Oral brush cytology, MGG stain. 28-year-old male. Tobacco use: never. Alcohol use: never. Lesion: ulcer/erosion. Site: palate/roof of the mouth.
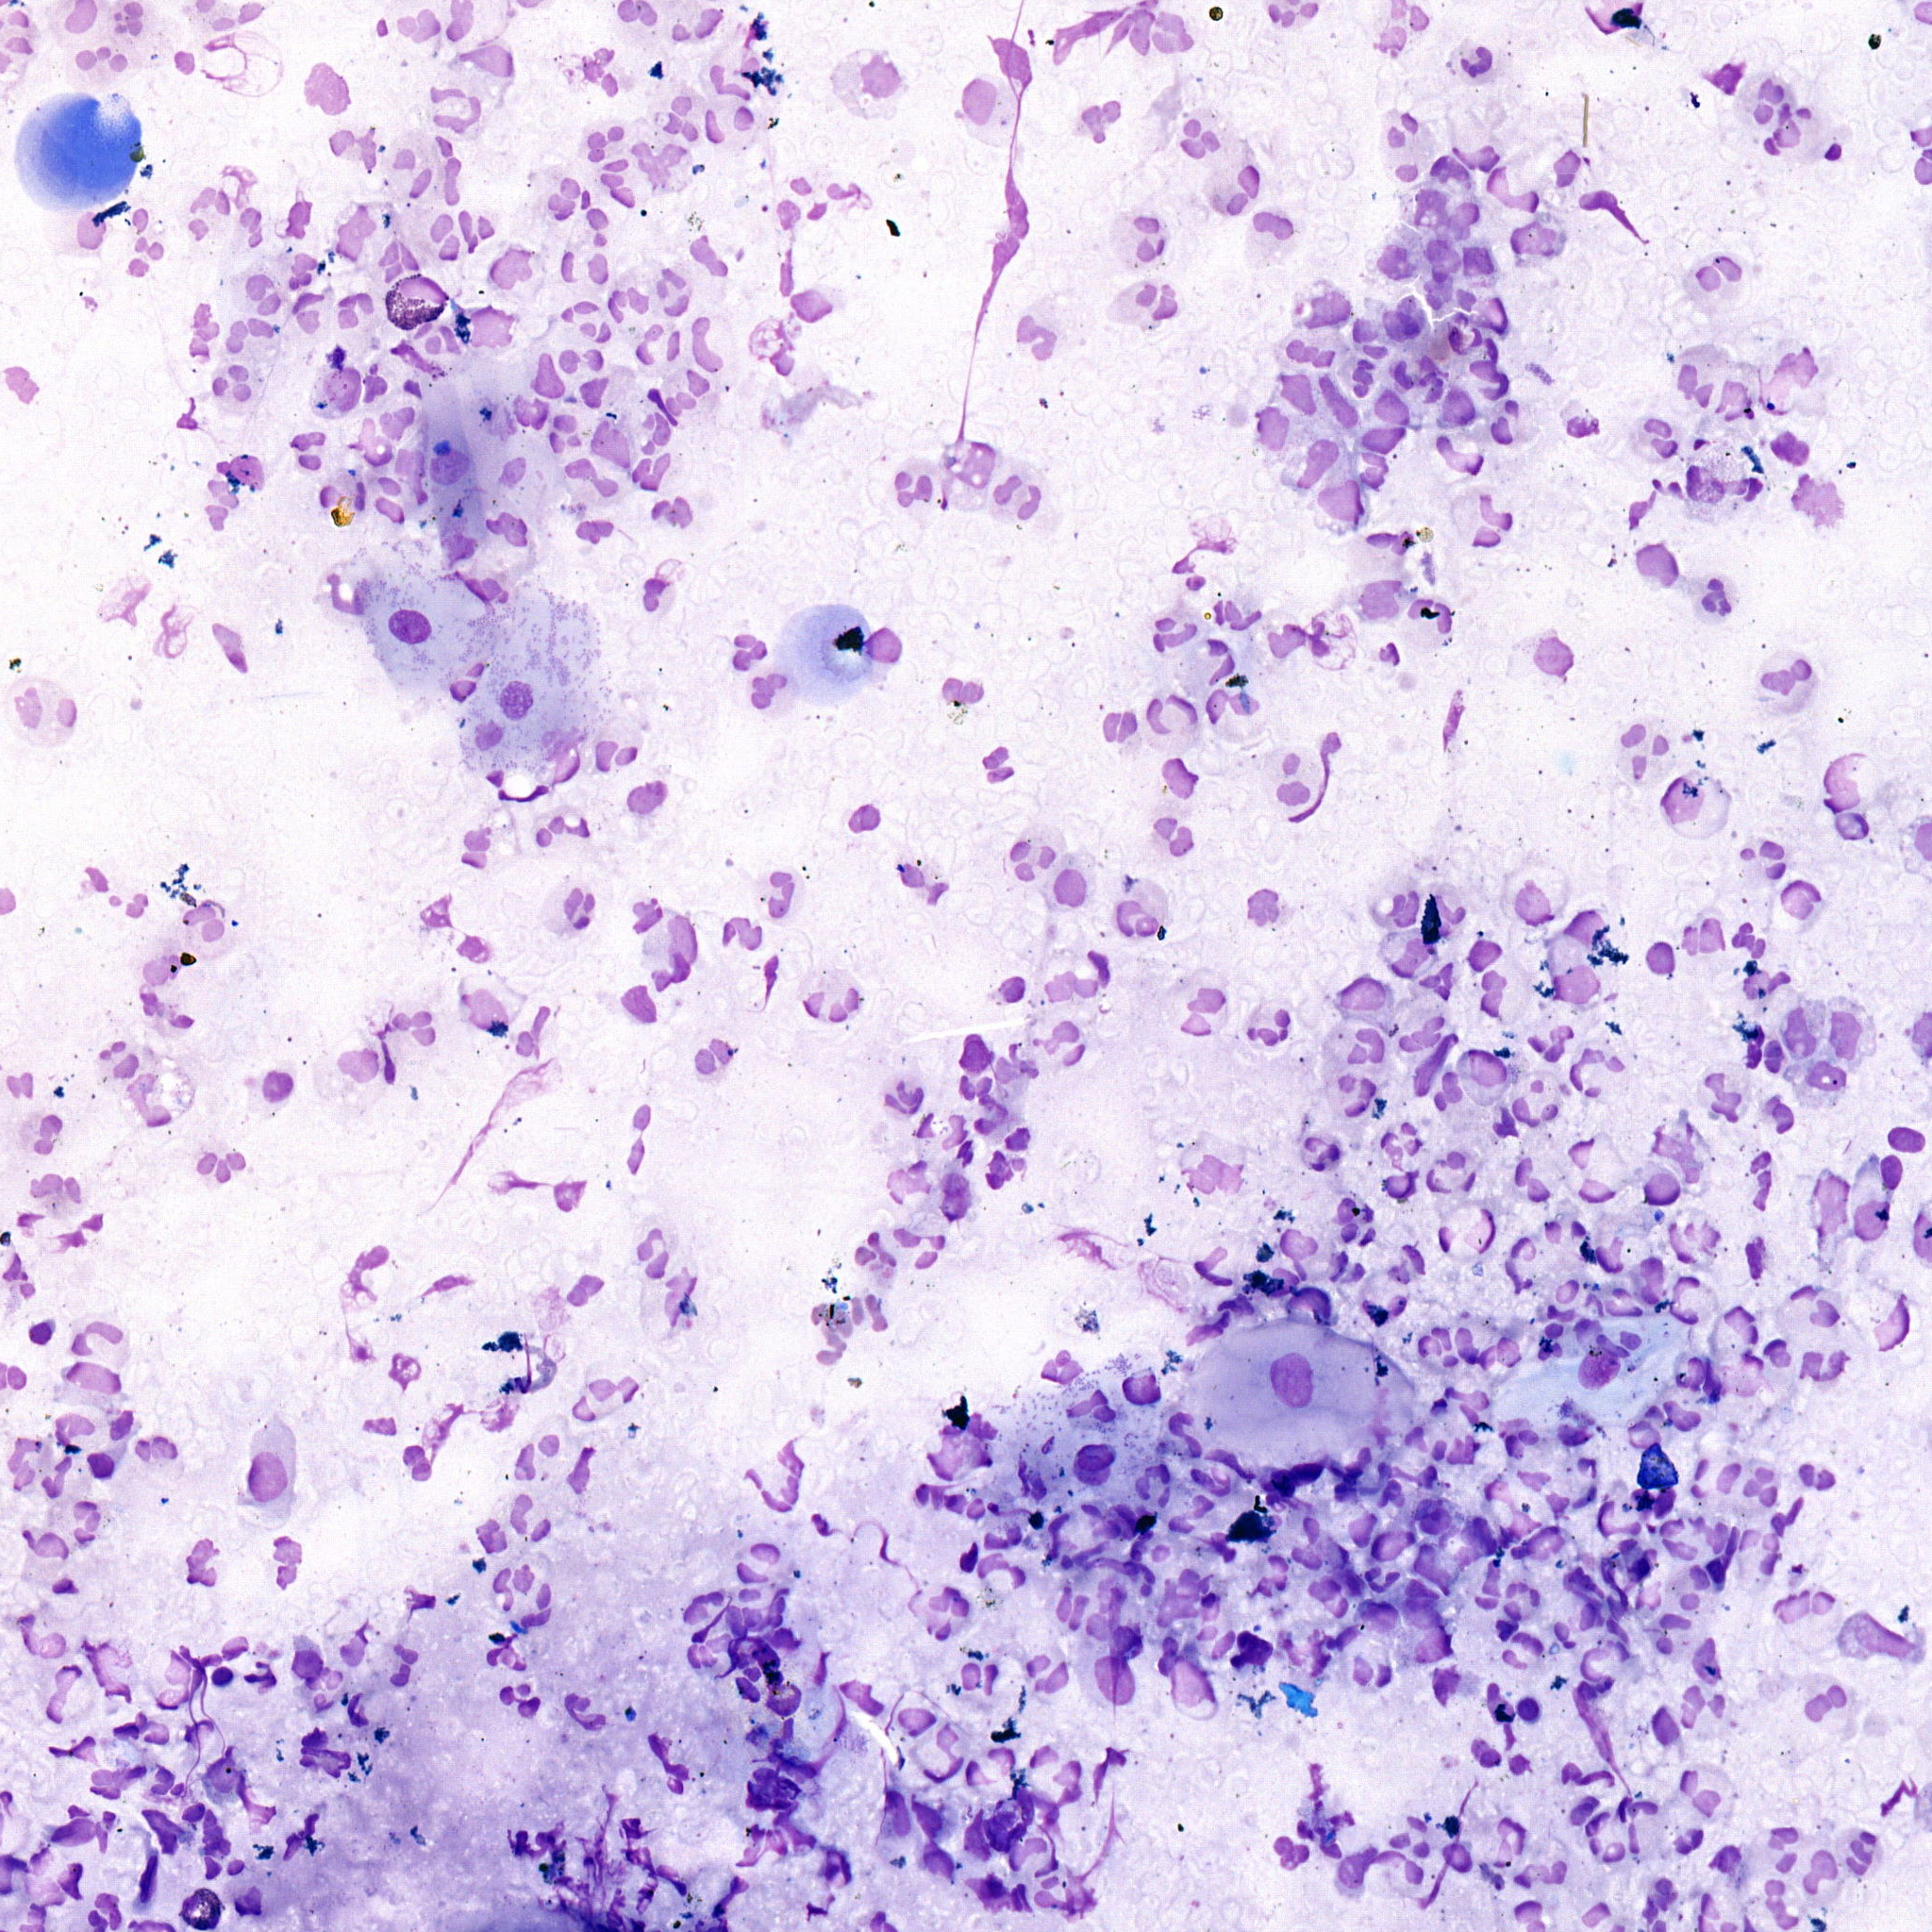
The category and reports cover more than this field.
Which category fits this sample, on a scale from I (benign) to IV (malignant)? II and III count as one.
Category II or III: mild changes up to atypical or suspicious cells, not definitely malignant.
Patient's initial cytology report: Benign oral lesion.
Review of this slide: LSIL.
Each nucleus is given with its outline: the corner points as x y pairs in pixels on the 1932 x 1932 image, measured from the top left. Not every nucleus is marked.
- [388 621 389 630 403 642 409 644 419 643 425 641 430 635 429 622 425 615 420 611 400 609 393 612]: nucleus
- [499 697 500 706 509 718 518 719 523 717 532 706 533 696 531 689 524 682 513 681 508 683 503 689]: nucleus
- [1578 1367 1579 1382 1585 1388 1599 1388 1615 1376 1620 1364 1617 1357 1613 1354 1600 1347 1593 1347 1589 1350 1589 1353 1584 1357]: nucleus
- [1270 1368 1273 1389 1283 1402 1292 1407 1303 1407 1309 1403 1312 1394 1312 1373 1308 1362 1304 1357 1295 1353 1286 1354 1274 1360]: nucleus
- [1073 1466 1075 1476 1082 1483 1098 1485 1106 1480 1115 1459 1115 1452 1110 1445 1106 1443 1084 1444 1076 1452]: nucleus